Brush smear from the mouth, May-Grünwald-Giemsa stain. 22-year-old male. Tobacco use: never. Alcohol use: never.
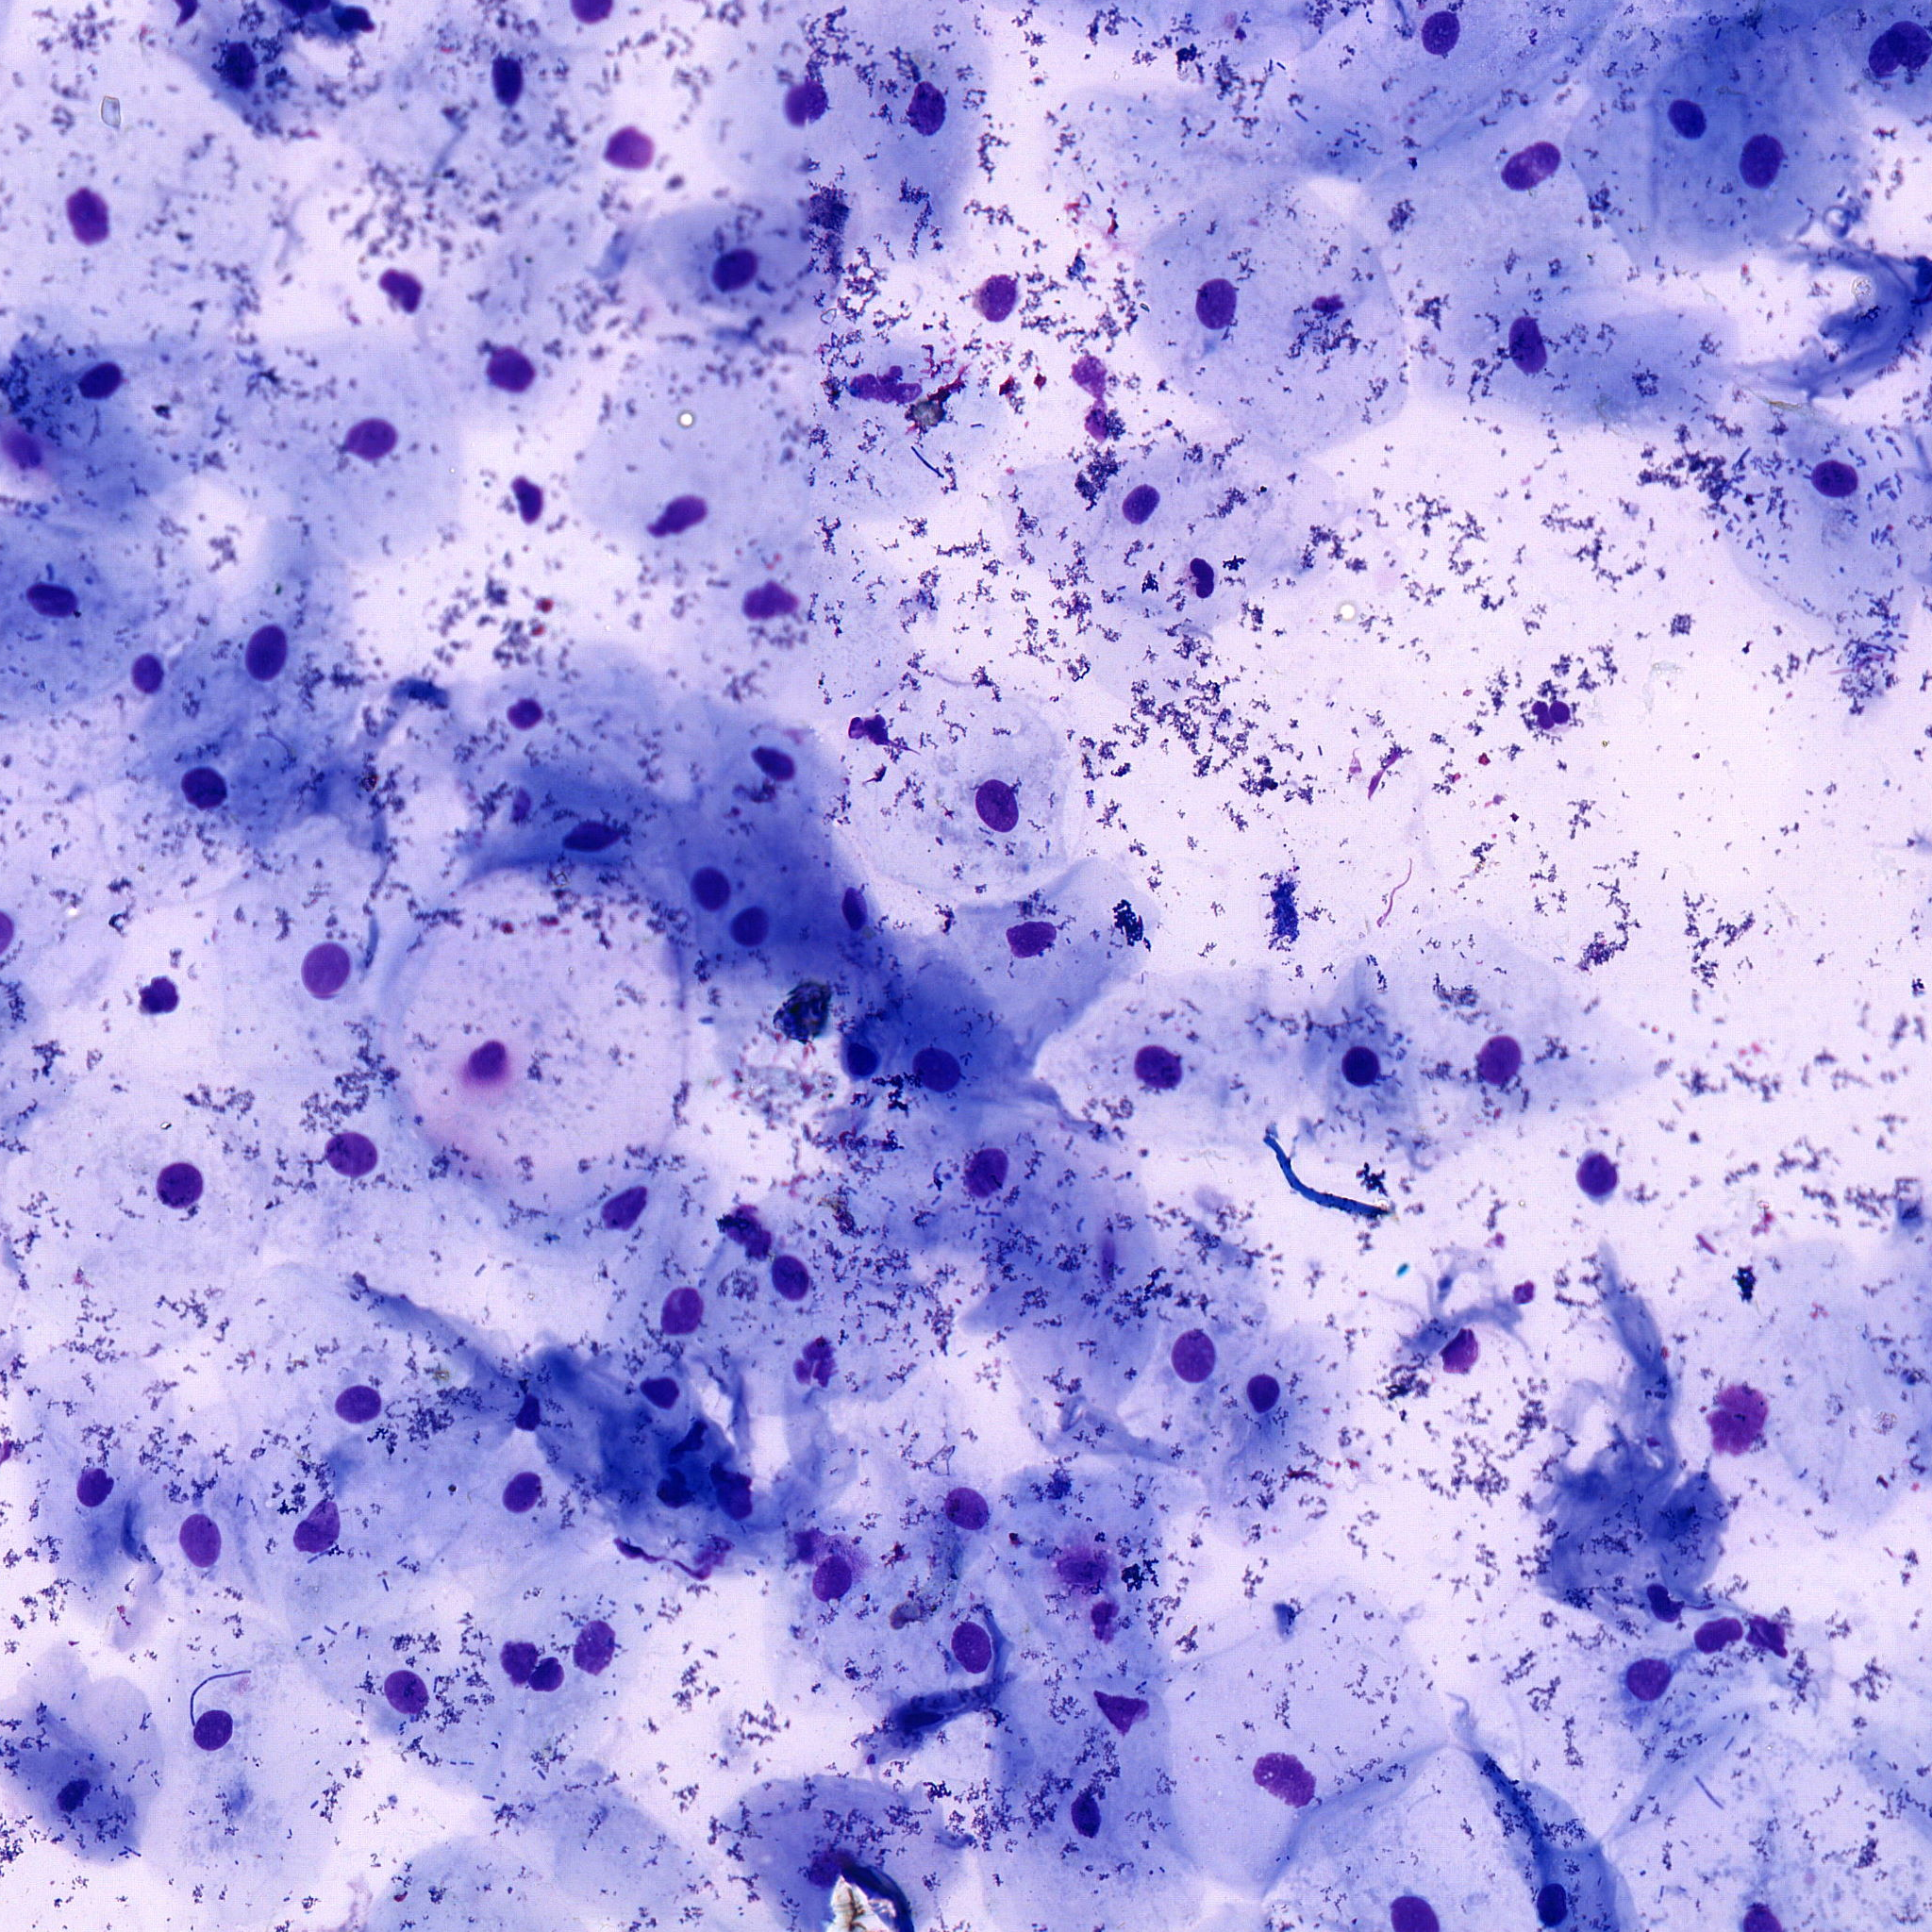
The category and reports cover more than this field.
Sample category I (scale I to IV): normal or benign squamous epithelial cells, no cytological atypia.
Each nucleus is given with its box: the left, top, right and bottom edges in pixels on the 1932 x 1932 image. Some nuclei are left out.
Nuclei: left=569, top=0, right=615, bottom=26; left=1421, top=11, right=1459, bottom=57; left=1870, top=22, right=1932, bottom=74; left=222, top=41, right=258, bottom=92; left=491, top=55, right=522, bottom=110; left=782, top=78, right=828, bottom=130; left=906, top=81, right=948, bottom=137; left=1667, top=97, right=1707, bottom=141; left=1738, top=132, right=1783, bottom=191; left=1500, top=142, right=1561, bottom=192; left=65, top=188, right=111, bottom=247; left=712, top=250, right=757, bottom=292; left=1196, top=277, right=1237, bottom=329; left=1507, top=318, right=1549, bottom=375; left=486, top=347, right=536, bottom=392; left=79, top=362, right=123, bottom=400; left=344, top=420, right=397, bottom=462; left=1811, top=459, right=1859, bottom=498; left=1122, top=482, right=1159, bottom=526; left=25, top=581, right=80, bottom=620; left=245, top=625, right=288, bottom=683; left=505, top=697, right=544, bottom=731; left=751, top=747, right=794, bottom=781; left=180, top=766, right=227, bottom=810; left=975, top=780, right=1017, bottom=833; left=562, top=817, right=620, bottom=854; left=691, top=867, right=729, bottom=911; left=729, top=907, right=769, bottom=947; left=1005, top=920, right=1058, bottom=960; left=303, top=941, right=352, bottom=996; left=845, top=1041, right=877, bottom=1077; left=1477, top=1033, right=1522, bottom=1087; left=469, top=1040, right=508, bottom=1082; left=1341, top=1045, right=1381, bottom=1090; left=1133, top=1045, right=1184, bottom=1091; left=912, top=1047, right=960, bottom=1093; left=325, top=1132, right=379, bottom=1177; left=965, top=1147, right=1008, bottom=1199; left=156, top=1163, right=204, bottom=1210; left=774, top=1256, right=808, bottom=1300; left=661, top=1287, right=707, bottom=1334; left=1439, top=1328, right=1480, bottom=1374; left=1172, top=1329, right=1216, bottom=1383; left=1246, top=1374, right=1280, bottom=1414; left=334, top=1385, right=382, bottom=1424; left=78, top=1468, right=113, bottom=1506; left=502, top=1472, right=543, bottom=1514; left=943, top=1487, right=990, bottom=1531; left=294, top=1499, right=341, bottom=1553; left=179, top=1514, right=220, bottom=1569; left=1056, top=1551, right=1107, bottom=1586; left=813, top=1555, right=852, bottom=1602; left=953, top=1622, right=991, bottom=1674; left=573, top=1622, right=614, bottom=1675; left=1627, top=1658, right=1672, bottom=1701; left=382, top=1670, right=429, bottom=1715; left=192, top=1710, right=233, bottom=1751; left=1253, top=1752, right=1316, bottom=1807; left=58, top=1779, right=90, bottom=1814; left=1071, top=1790, right=1101, bottom=1838; left=1536, top=1883, right=1569, bottom=1929; left=1390, top=1892, right=1441, bottom=1932; left=1742, top=1903, right=1782, bottom=1932
Original report on the patient: Normal.
Later read of this slide: Normal.